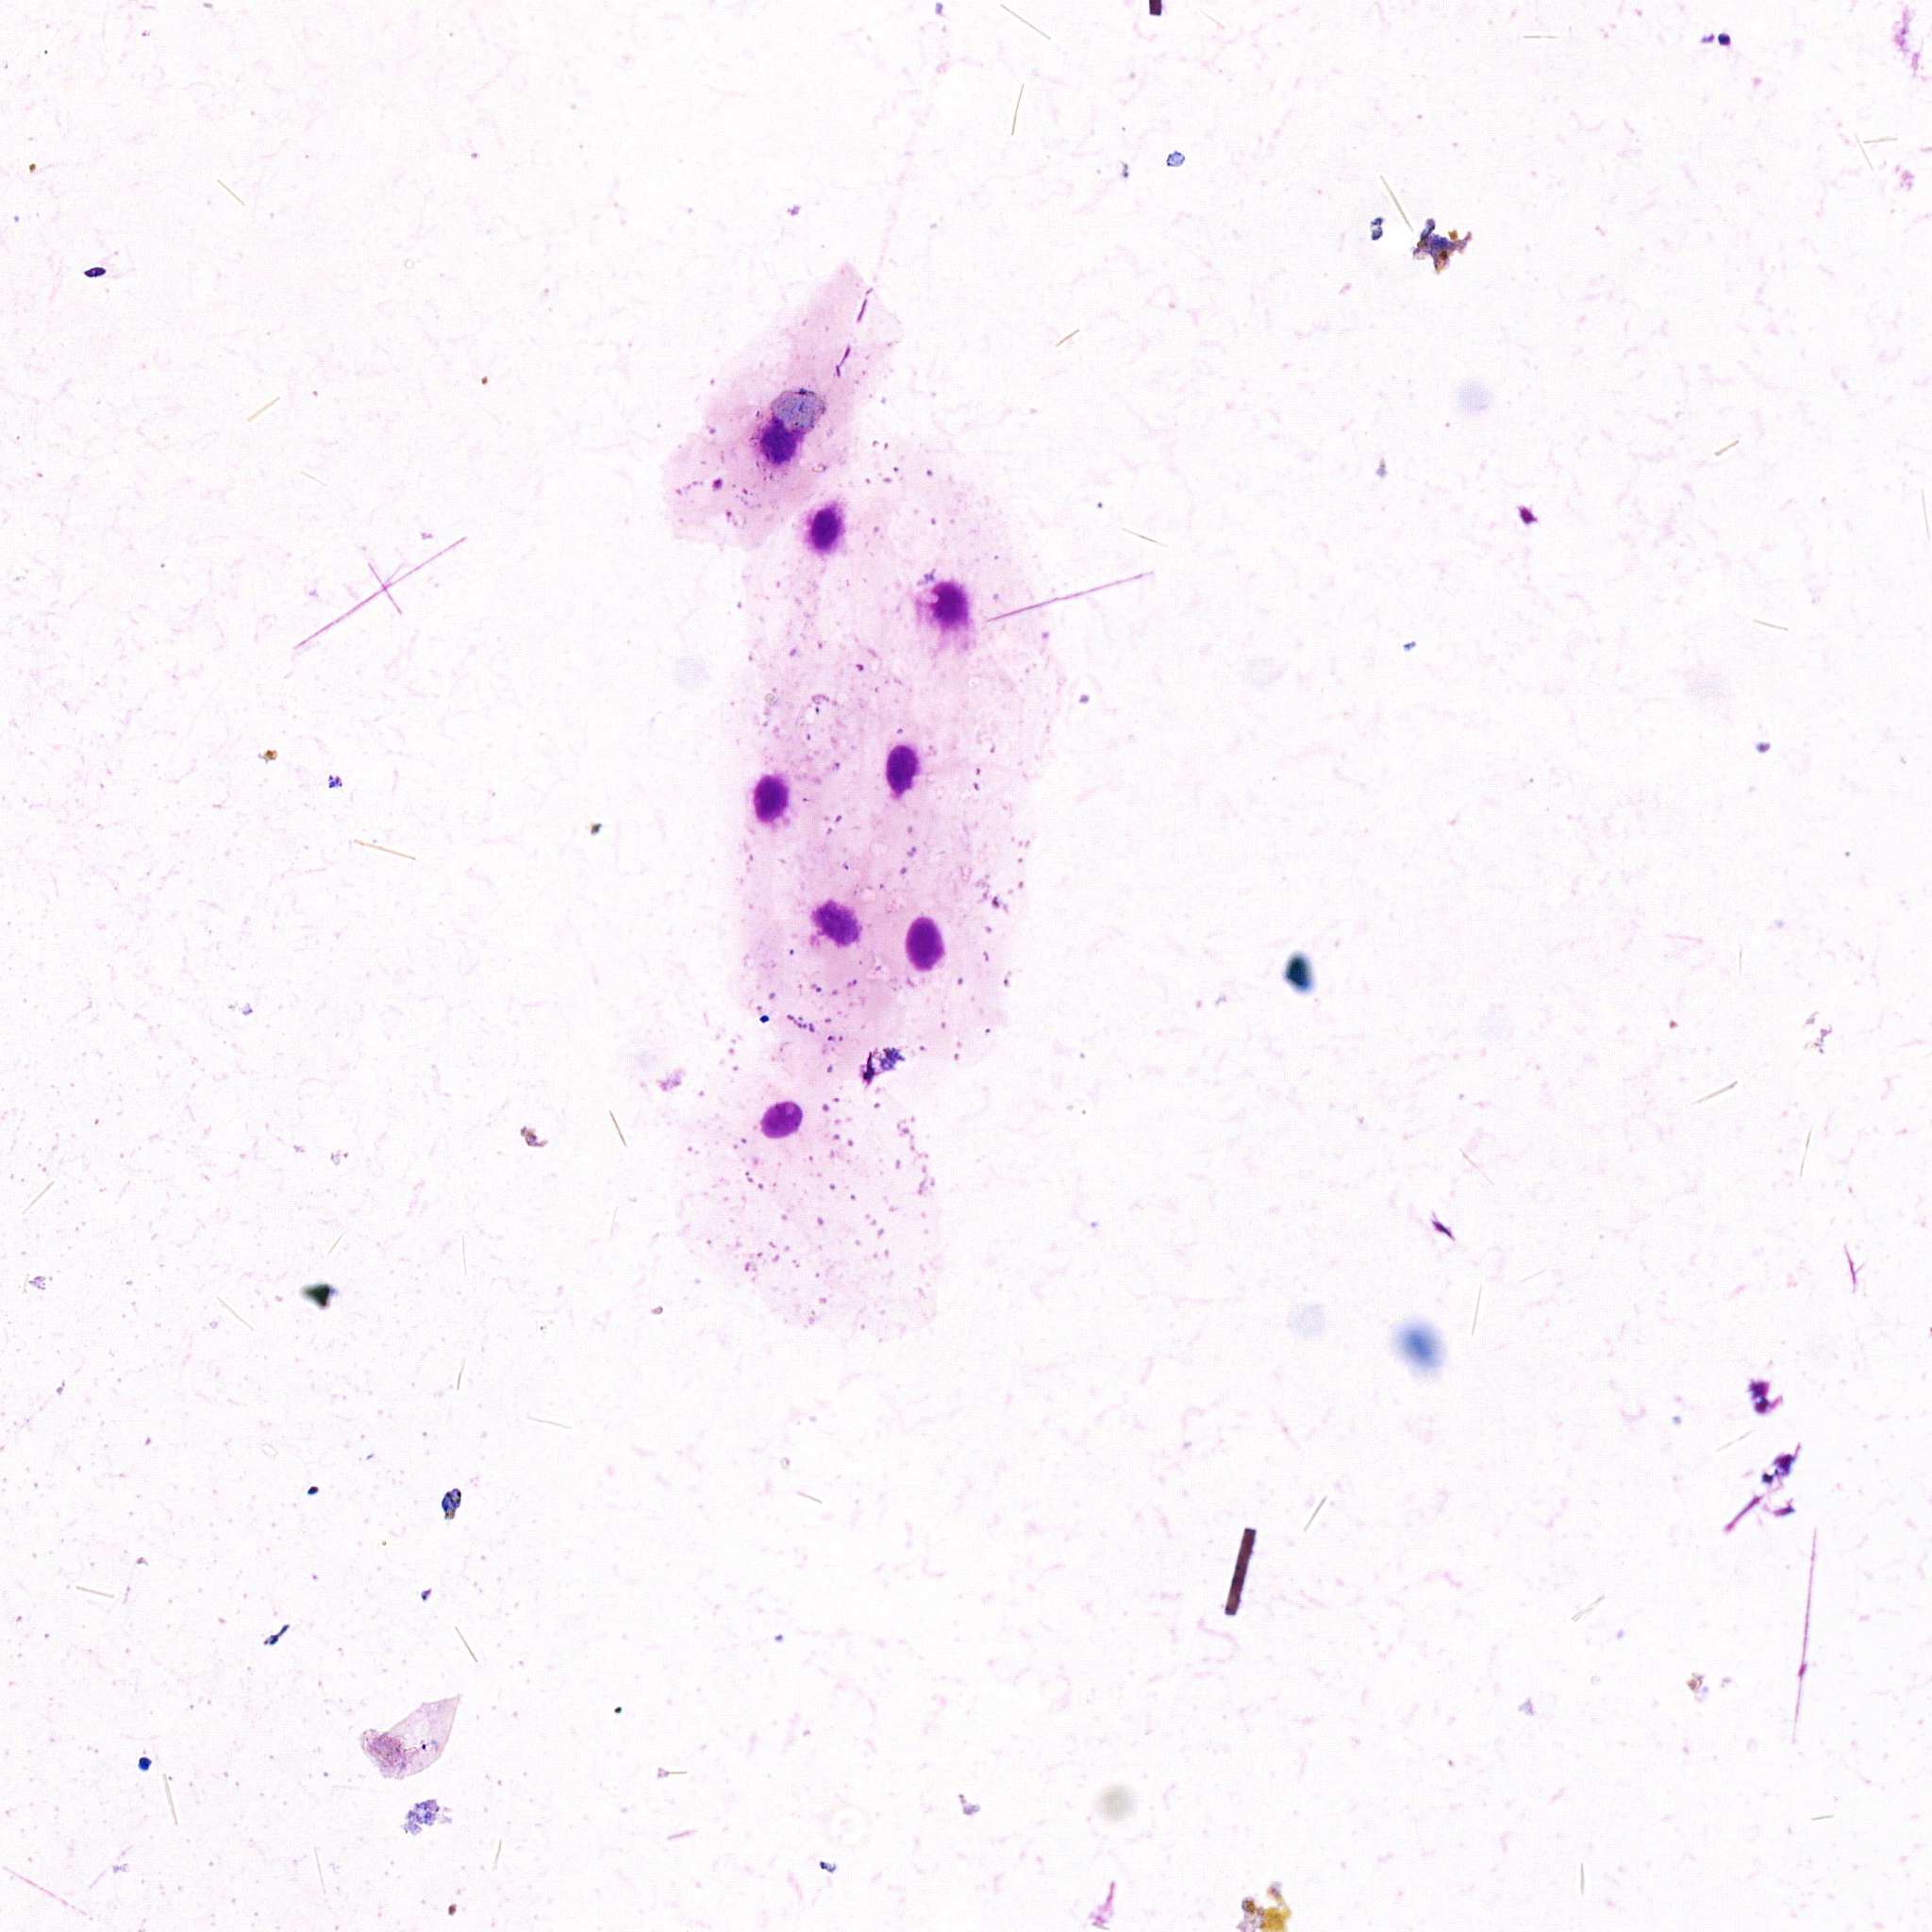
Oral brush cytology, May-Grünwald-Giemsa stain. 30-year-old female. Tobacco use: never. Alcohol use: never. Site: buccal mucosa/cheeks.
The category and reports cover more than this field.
The sample was graded category I on a scale from I to IV: normal or benign squamous epithelial cells, no cytological atypia.
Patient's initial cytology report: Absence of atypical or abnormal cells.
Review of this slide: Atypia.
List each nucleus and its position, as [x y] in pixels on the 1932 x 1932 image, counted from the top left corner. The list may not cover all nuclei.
Nuclei: [778 441]; [826 530]; [950 606]; [904 771]; [772 799]; [838 923]; [925 944]; [782 1121]